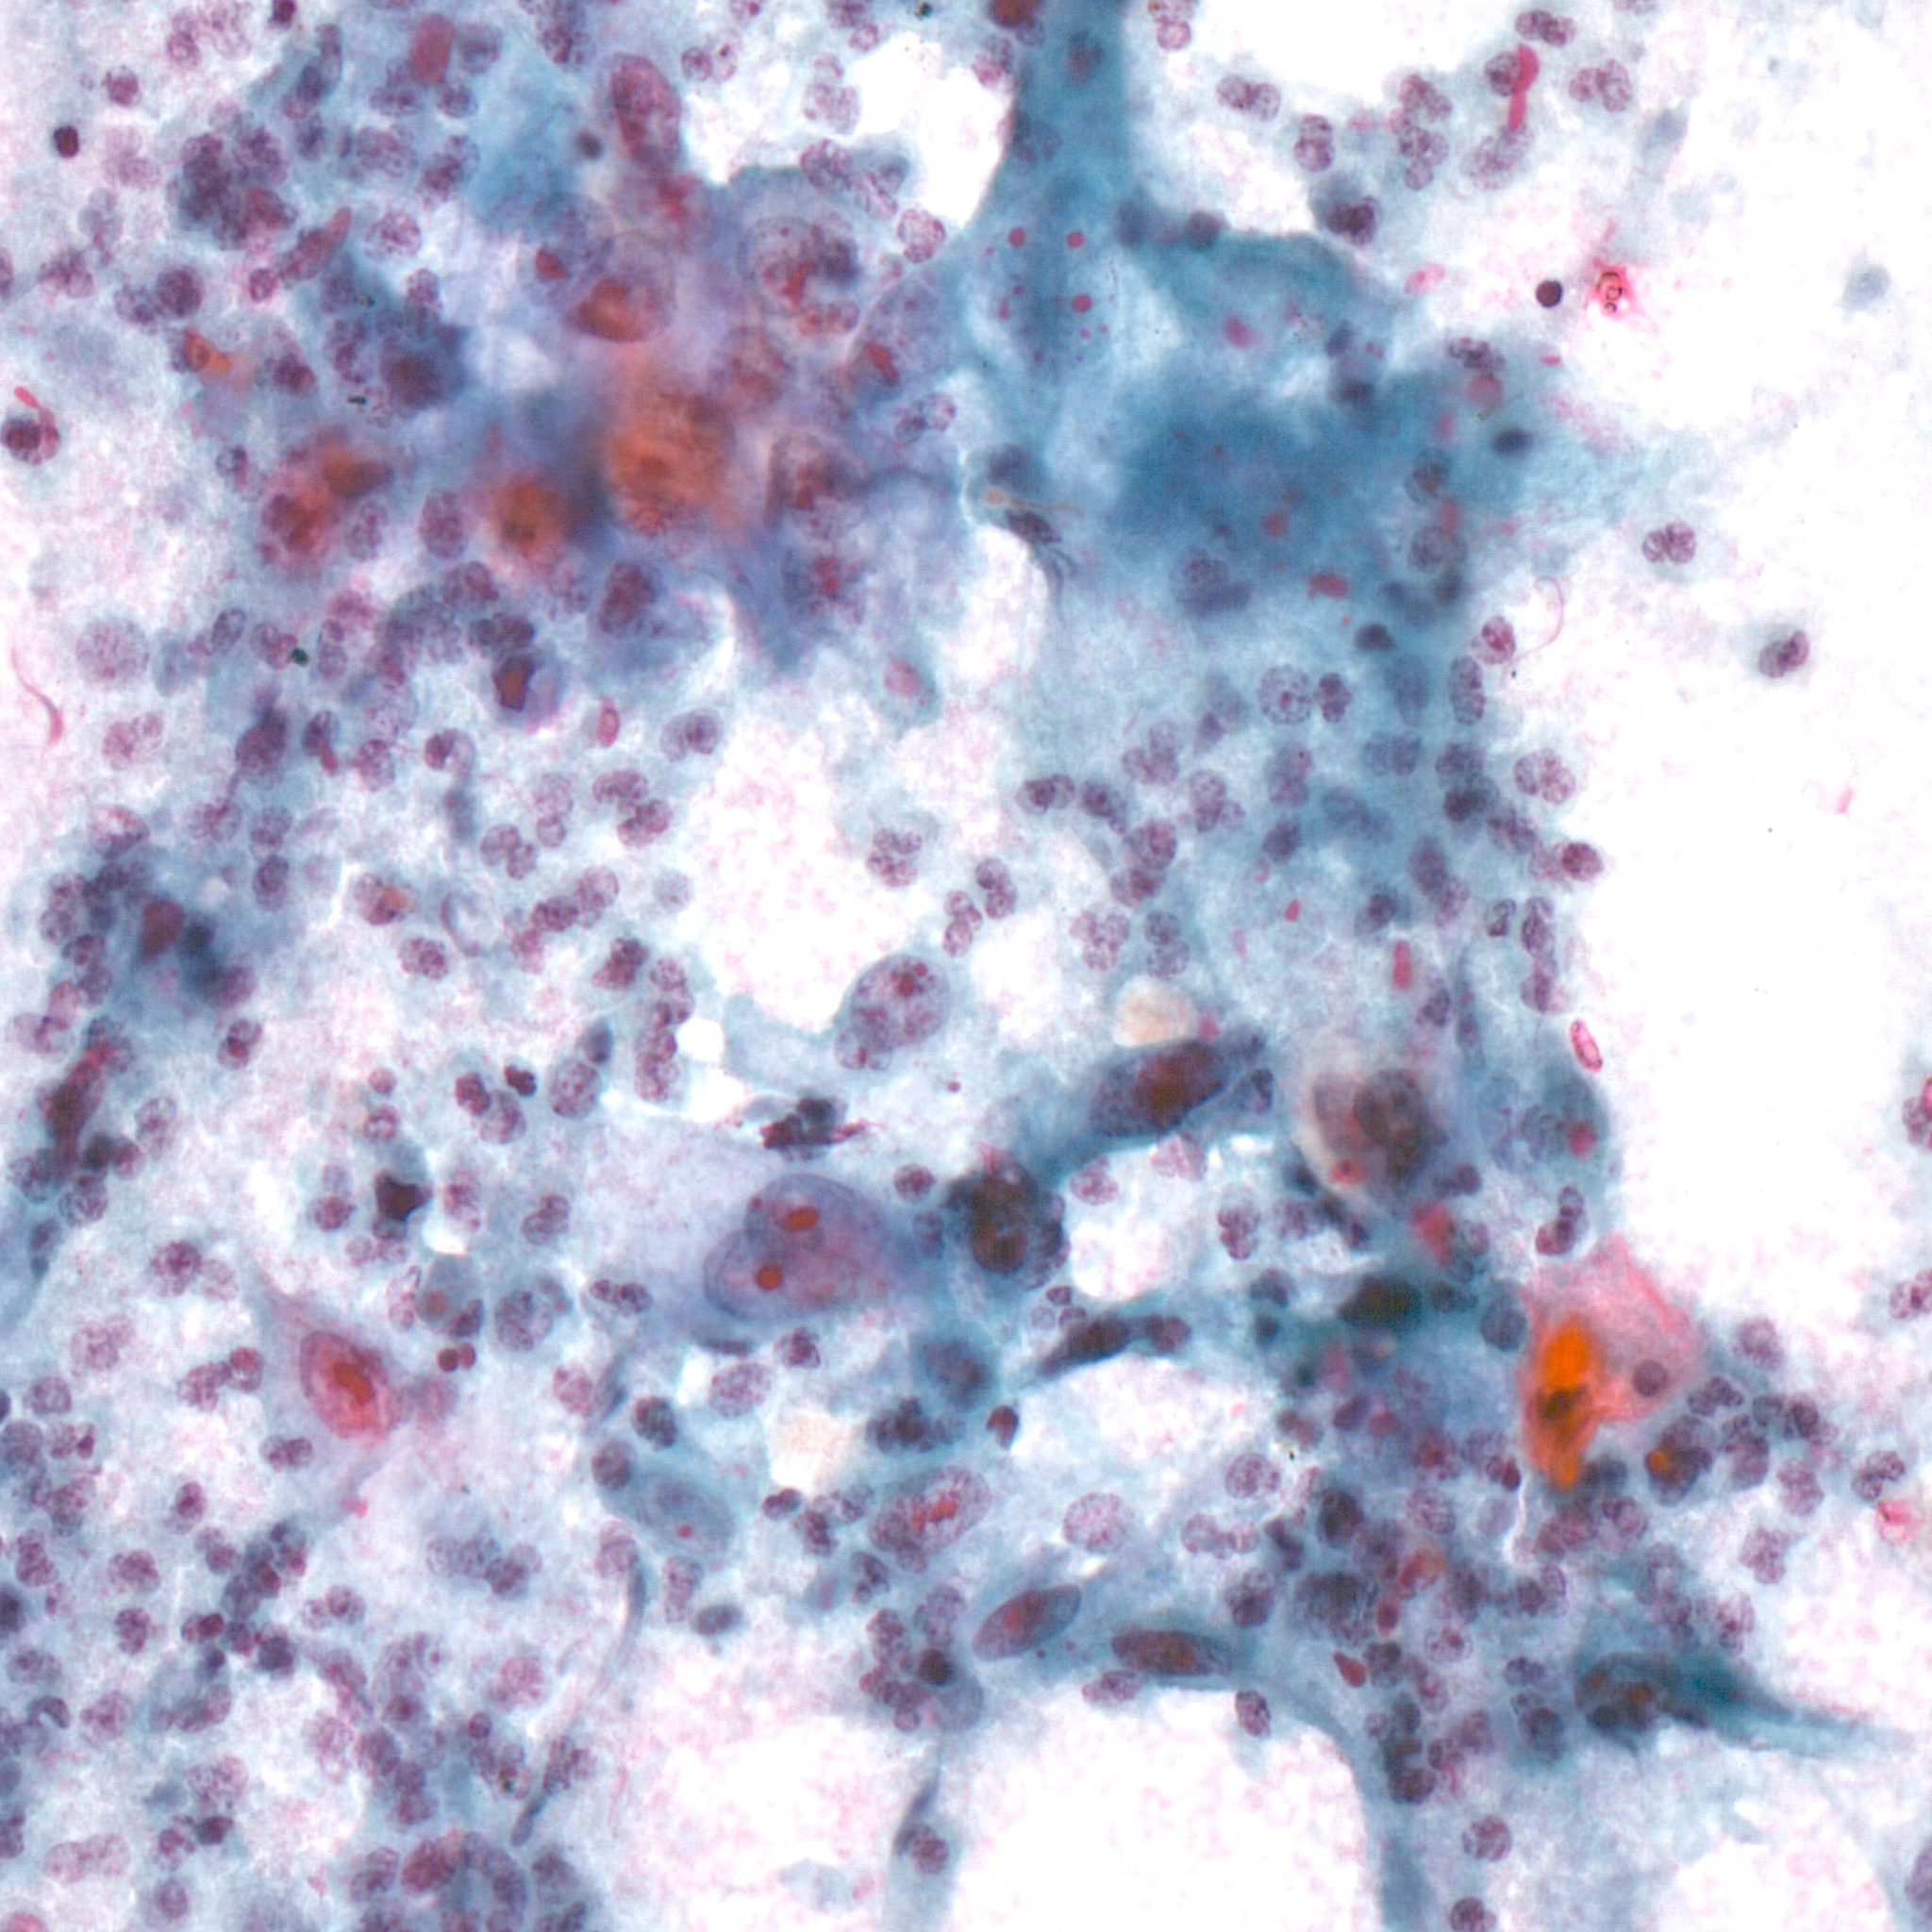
Oral brush cytology, Pap stain.
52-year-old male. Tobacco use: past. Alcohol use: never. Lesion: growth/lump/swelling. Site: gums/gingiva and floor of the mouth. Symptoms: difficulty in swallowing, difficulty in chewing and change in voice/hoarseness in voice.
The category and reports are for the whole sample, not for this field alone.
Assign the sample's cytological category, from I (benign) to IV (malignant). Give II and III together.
Category IV: malignant cells with marked atypia.
First report, for the patient: Squamous cell carcinoma.
Second report, for this slide: Cell scant, binucleation, crumpled chromatin visible; SCC.
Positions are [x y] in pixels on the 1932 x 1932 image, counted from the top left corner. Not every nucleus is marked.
Nuclei: [1164 1092]; [814 1220]; [774 1278]; [345 1386]; [930 1518]; [1331 1609]; [1027 1622]; [1173 1654]